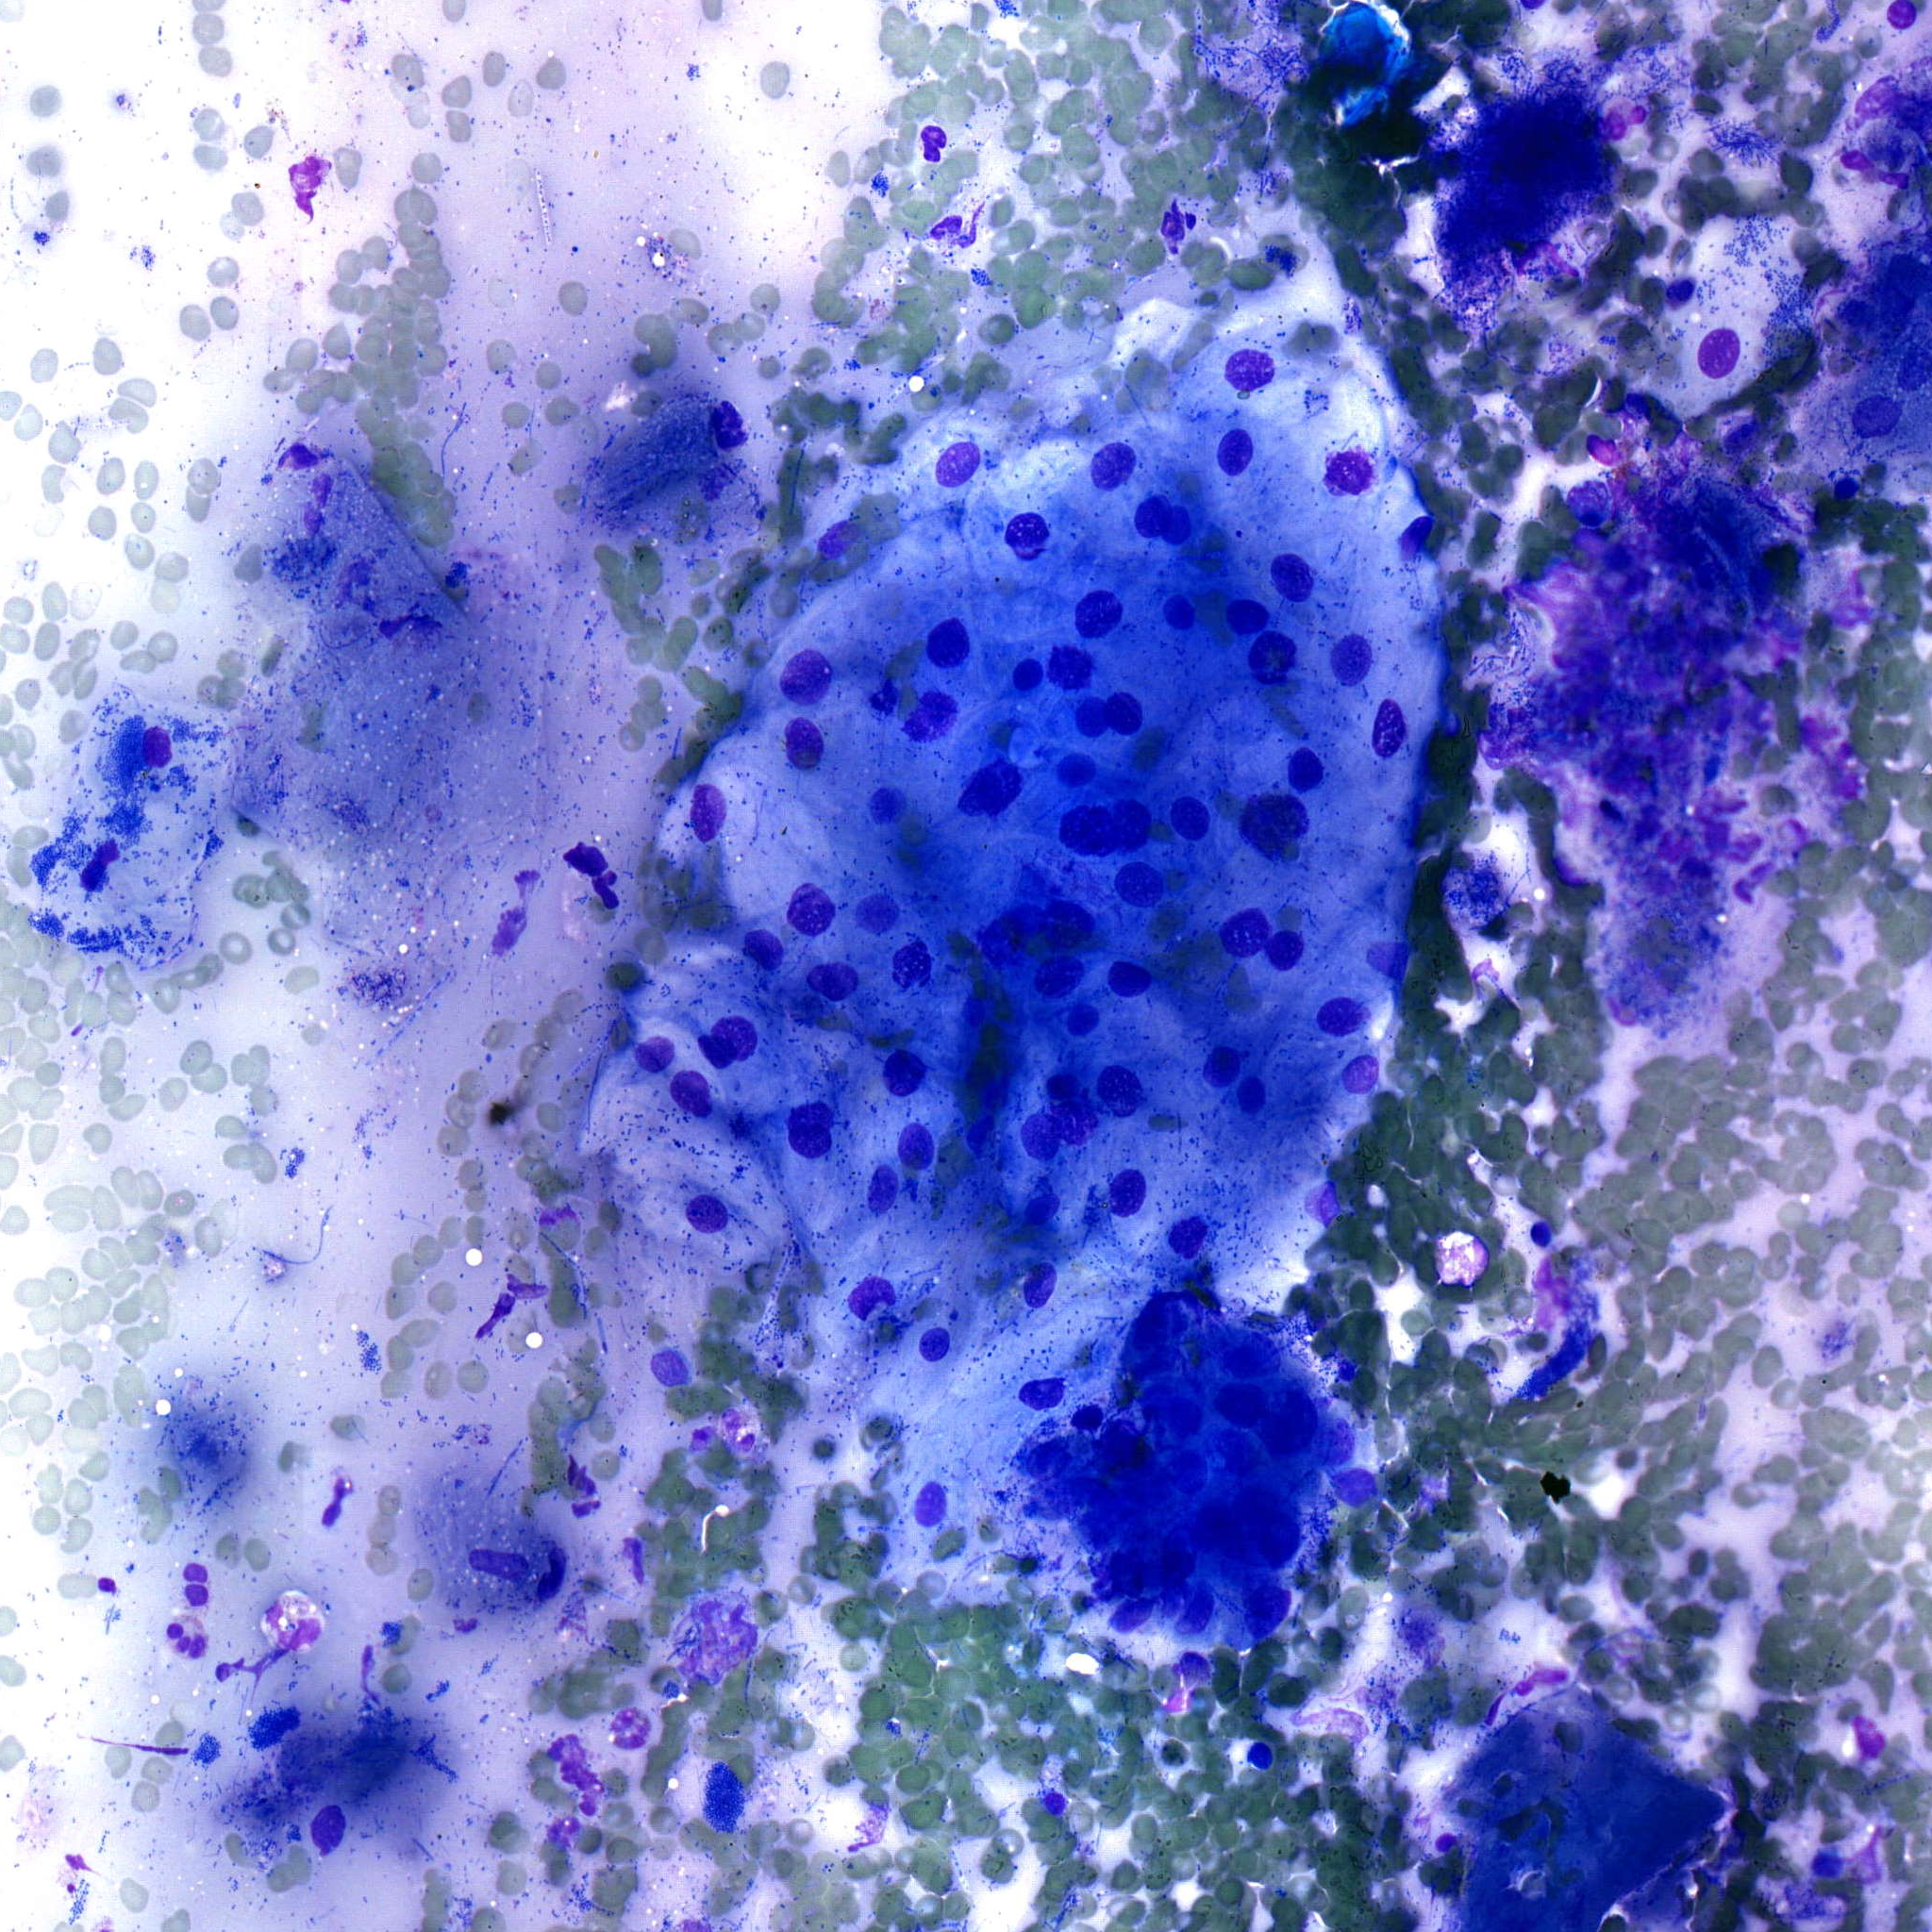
Oral brush cytology, May-Grünwald-Giemsa stain.
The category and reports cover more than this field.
The sample was graded category II or III on a scale from I to IV: mild changes up to atypical or suspicious cells, not definitely malignant.
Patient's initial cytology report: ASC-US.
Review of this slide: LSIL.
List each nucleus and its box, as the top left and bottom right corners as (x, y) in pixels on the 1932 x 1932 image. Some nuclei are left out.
Nuclei: (1224, 350), (1272, 389); (1855, 400), (1900, 436); (1217, 428), (1254, 475); (936, 442), (979, 487); (1090, 441), (1136, 490); (1325, 450), (1374, 492); (1134, 497), (1172, 538); (1004, 512), (1049, 559); (1270, 553), (1314, 601); (1163, 595), (1195, 629); (1074, 591), (1123, 638); (1225, 598), (1269, 636); (925, 618), (970, 668); (1248, 630), (1296, 684); (1330, 634), (1373, 686); (1047, 645), (1093, 690); (1011, 658), (1043, 691); (779, 649), (832, 704); (1103, 691), (1142, 734); (1078, 698), (1104, 735); (1371, 699), (1407, 758); (783, 717), (824, 769); (1057, 752), (1095, 787); (1287, 747), (1324, 792); (958, 759), (1022, 817); (868, 788), (902, 823); (689, 784), (725, 842); (1169, 795), (1210, 840); (1241, 796), (1308, 852); (1115, 802), (1152, 849); (1058, 805), (1116, 855); (1114, 861), (1165, 907); (787, 884), (836, 936); (855, 894), (898, 933); (1219, 908), (1270, 958); (741, 929), (783, 971); (1265, 930), (1304, 970); (891, 940), (932, 990); (1038, 956), (1083, 999); (1108, 960), (1152, 998); (806, 962), (858, 1001); (1316, 996), (1368, 1036); (1065, 1003), (1099, 1036); (698, 1016), (758, 1068); (637, 1036), (674, 1071); (1203, 1045), (1242, 1088); (882, 1048), (926, 1096); (1045, 1074), (1083, 1102); (1095, 1065), (1142, 1116); (673, 1073), (711, 1117); (1235, 1076), (1266, 1114); (787, 1101), (833, 1158); (1020, 1110), (1060, 1160); (897, 1123), (935, 1172); (867, 1165), (899, 1214); (1108, 1169), (1146, 1216); (685, 1193), (729, 1233); (1167, 1215), (1208, 1259); (1022, 1262), (1057, 1307); (847, 1275), (895, 1320); (918, 1326), (951, 1362); (1019, 1377), (1064, 1410)